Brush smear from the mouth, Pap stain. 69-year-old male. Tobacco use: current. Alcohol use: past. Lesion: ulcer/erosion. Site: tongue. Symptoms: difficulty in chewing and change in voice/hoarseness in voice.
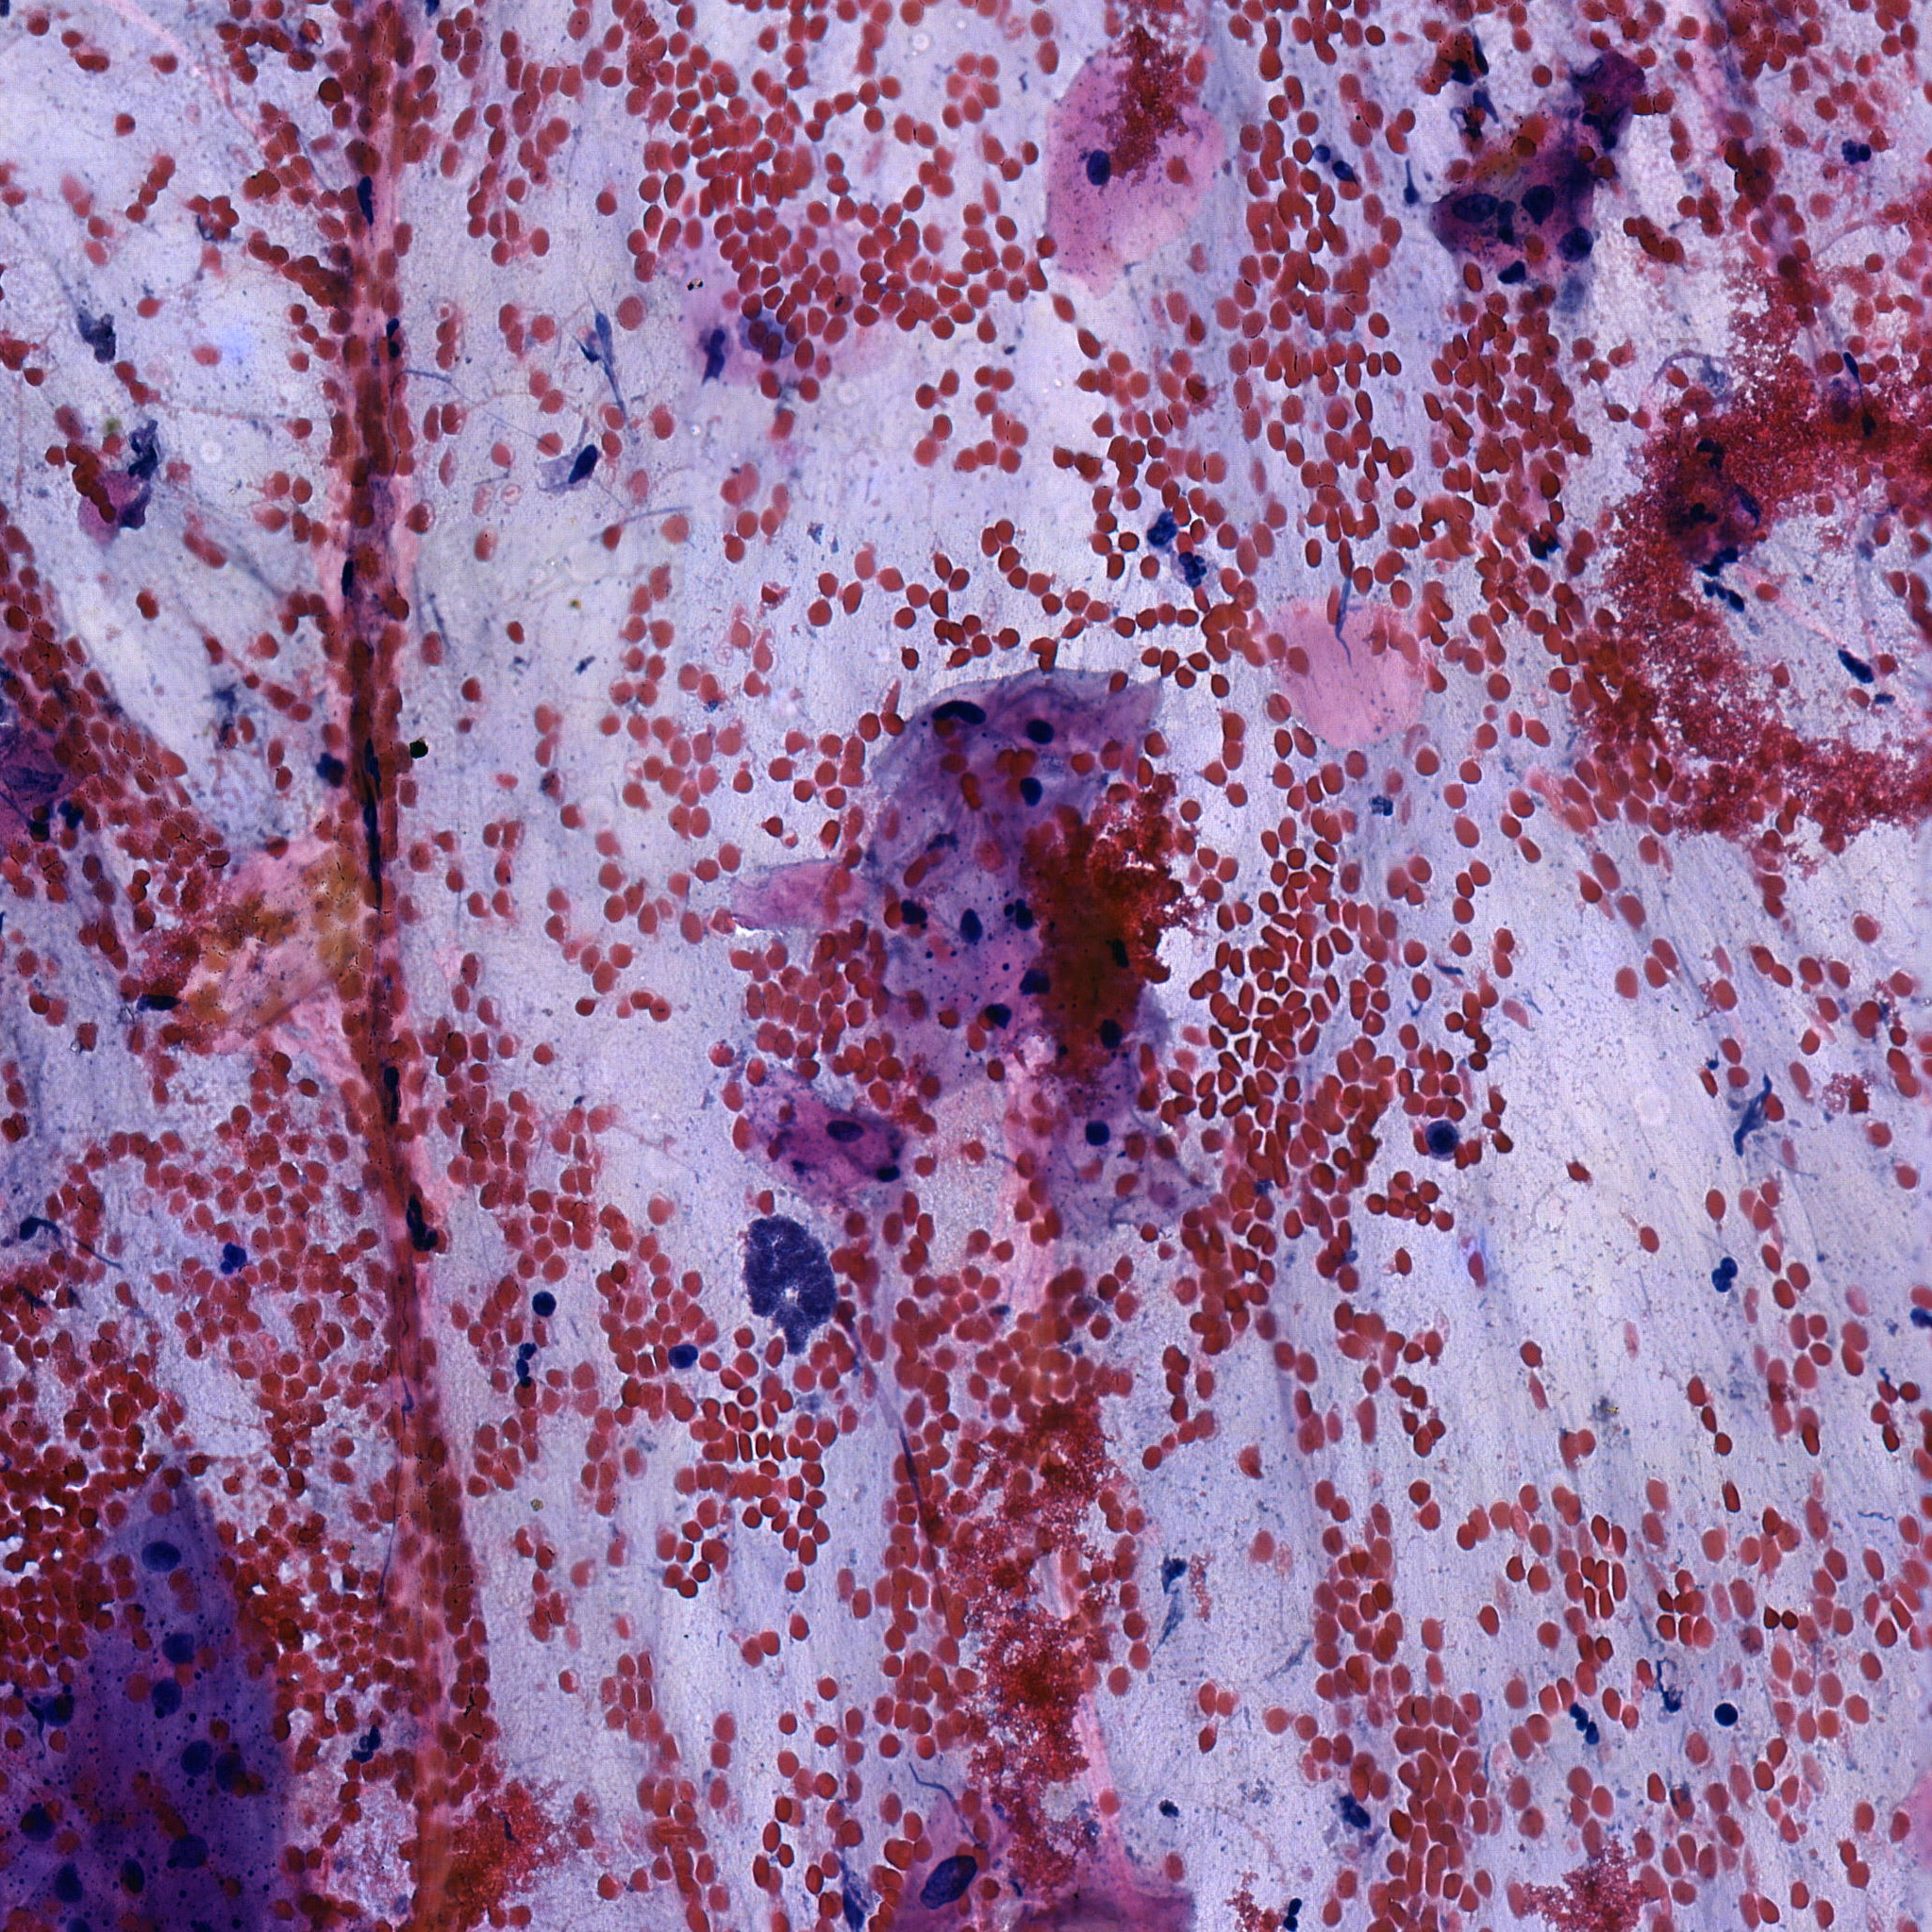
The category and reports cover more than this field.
The sample was graded category I on a scale from I to IV: benign squamous cells without atypia.
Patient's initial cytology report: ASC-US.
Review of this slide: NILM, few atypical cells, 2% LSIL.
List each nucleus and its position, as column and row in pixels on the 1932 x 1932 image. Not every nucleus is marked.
Nuclei: column 1098, row 167; column 1475, row 208; column 958, row 712; column 1040, row 731; column 1031, row 791; column 914, row 912; column 1024, row 914; column 970, row 926; column 1119, row 953; column 1034, row 982; column 997, row 1015; column 1111, row 1034; column 845, row 1130; column 1097, row 1134; column 161, row 1556; column 178, row 1648; column 167, row 1699; column 58, row 1710; column 196, row 1758; column 230, row 1772; column 38, row 1823; column 188, row 1853; column 133, row 1876; column 68, row 1882; column 948, row 1882; column 76, row 1925